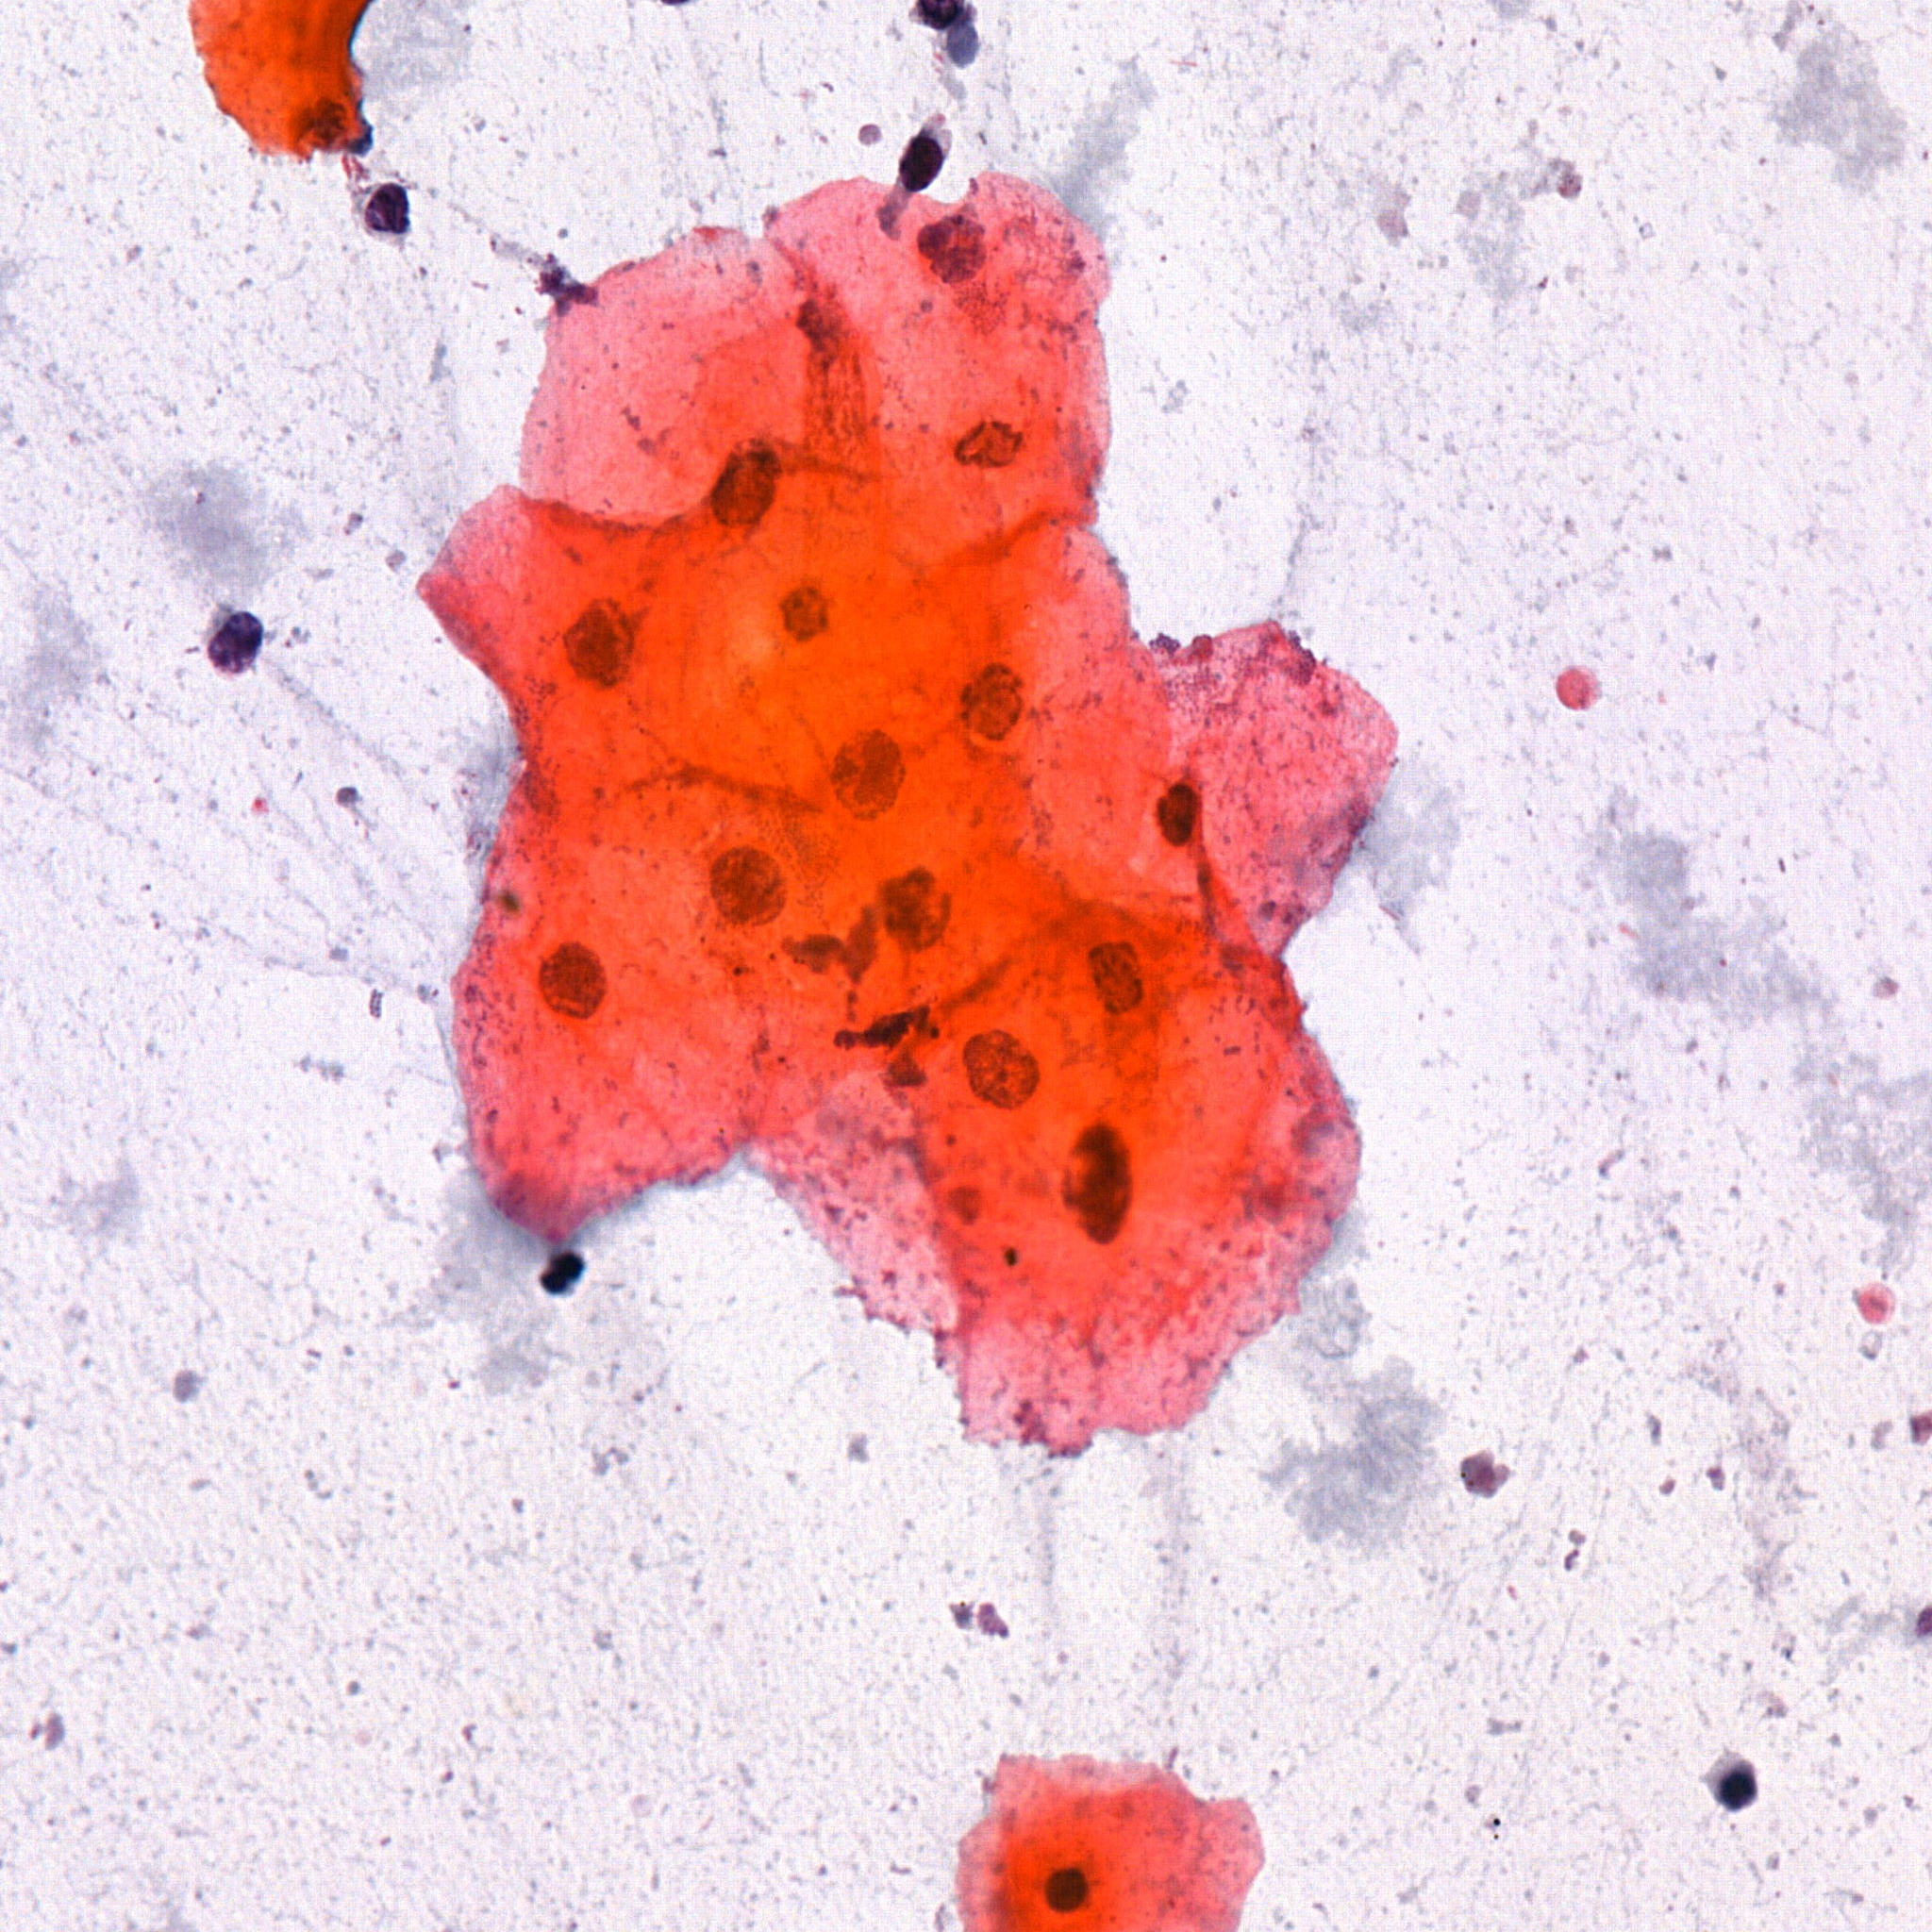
Oral brush cytology, Pap stain.
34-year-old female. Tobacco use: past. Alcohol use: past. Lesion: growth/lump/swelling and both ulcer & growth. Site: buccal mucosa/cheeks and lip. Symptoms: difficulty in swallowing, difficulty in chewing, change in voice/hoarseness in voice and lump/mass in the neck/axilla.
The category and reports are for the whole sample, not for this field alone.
The sample was graded category I on a scale from I to IV: benign squamous cells without atypia.
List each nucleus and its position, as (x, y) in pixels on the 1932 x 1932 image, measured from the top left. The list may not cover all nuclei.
Nuclei: (952, 249); (989, 445); (747, 482); (807, 614); (599, 643); (991, 702); (867, 774); (1176, 816); (750, 886); (918, 909); (1116, 978); (571, 981); (1002, 1071); (1096, 1167); (1107, 1210); (1066, 1889)
Patient's initial cytology report: Normal.
Review of this slide: Normal, not good stain.